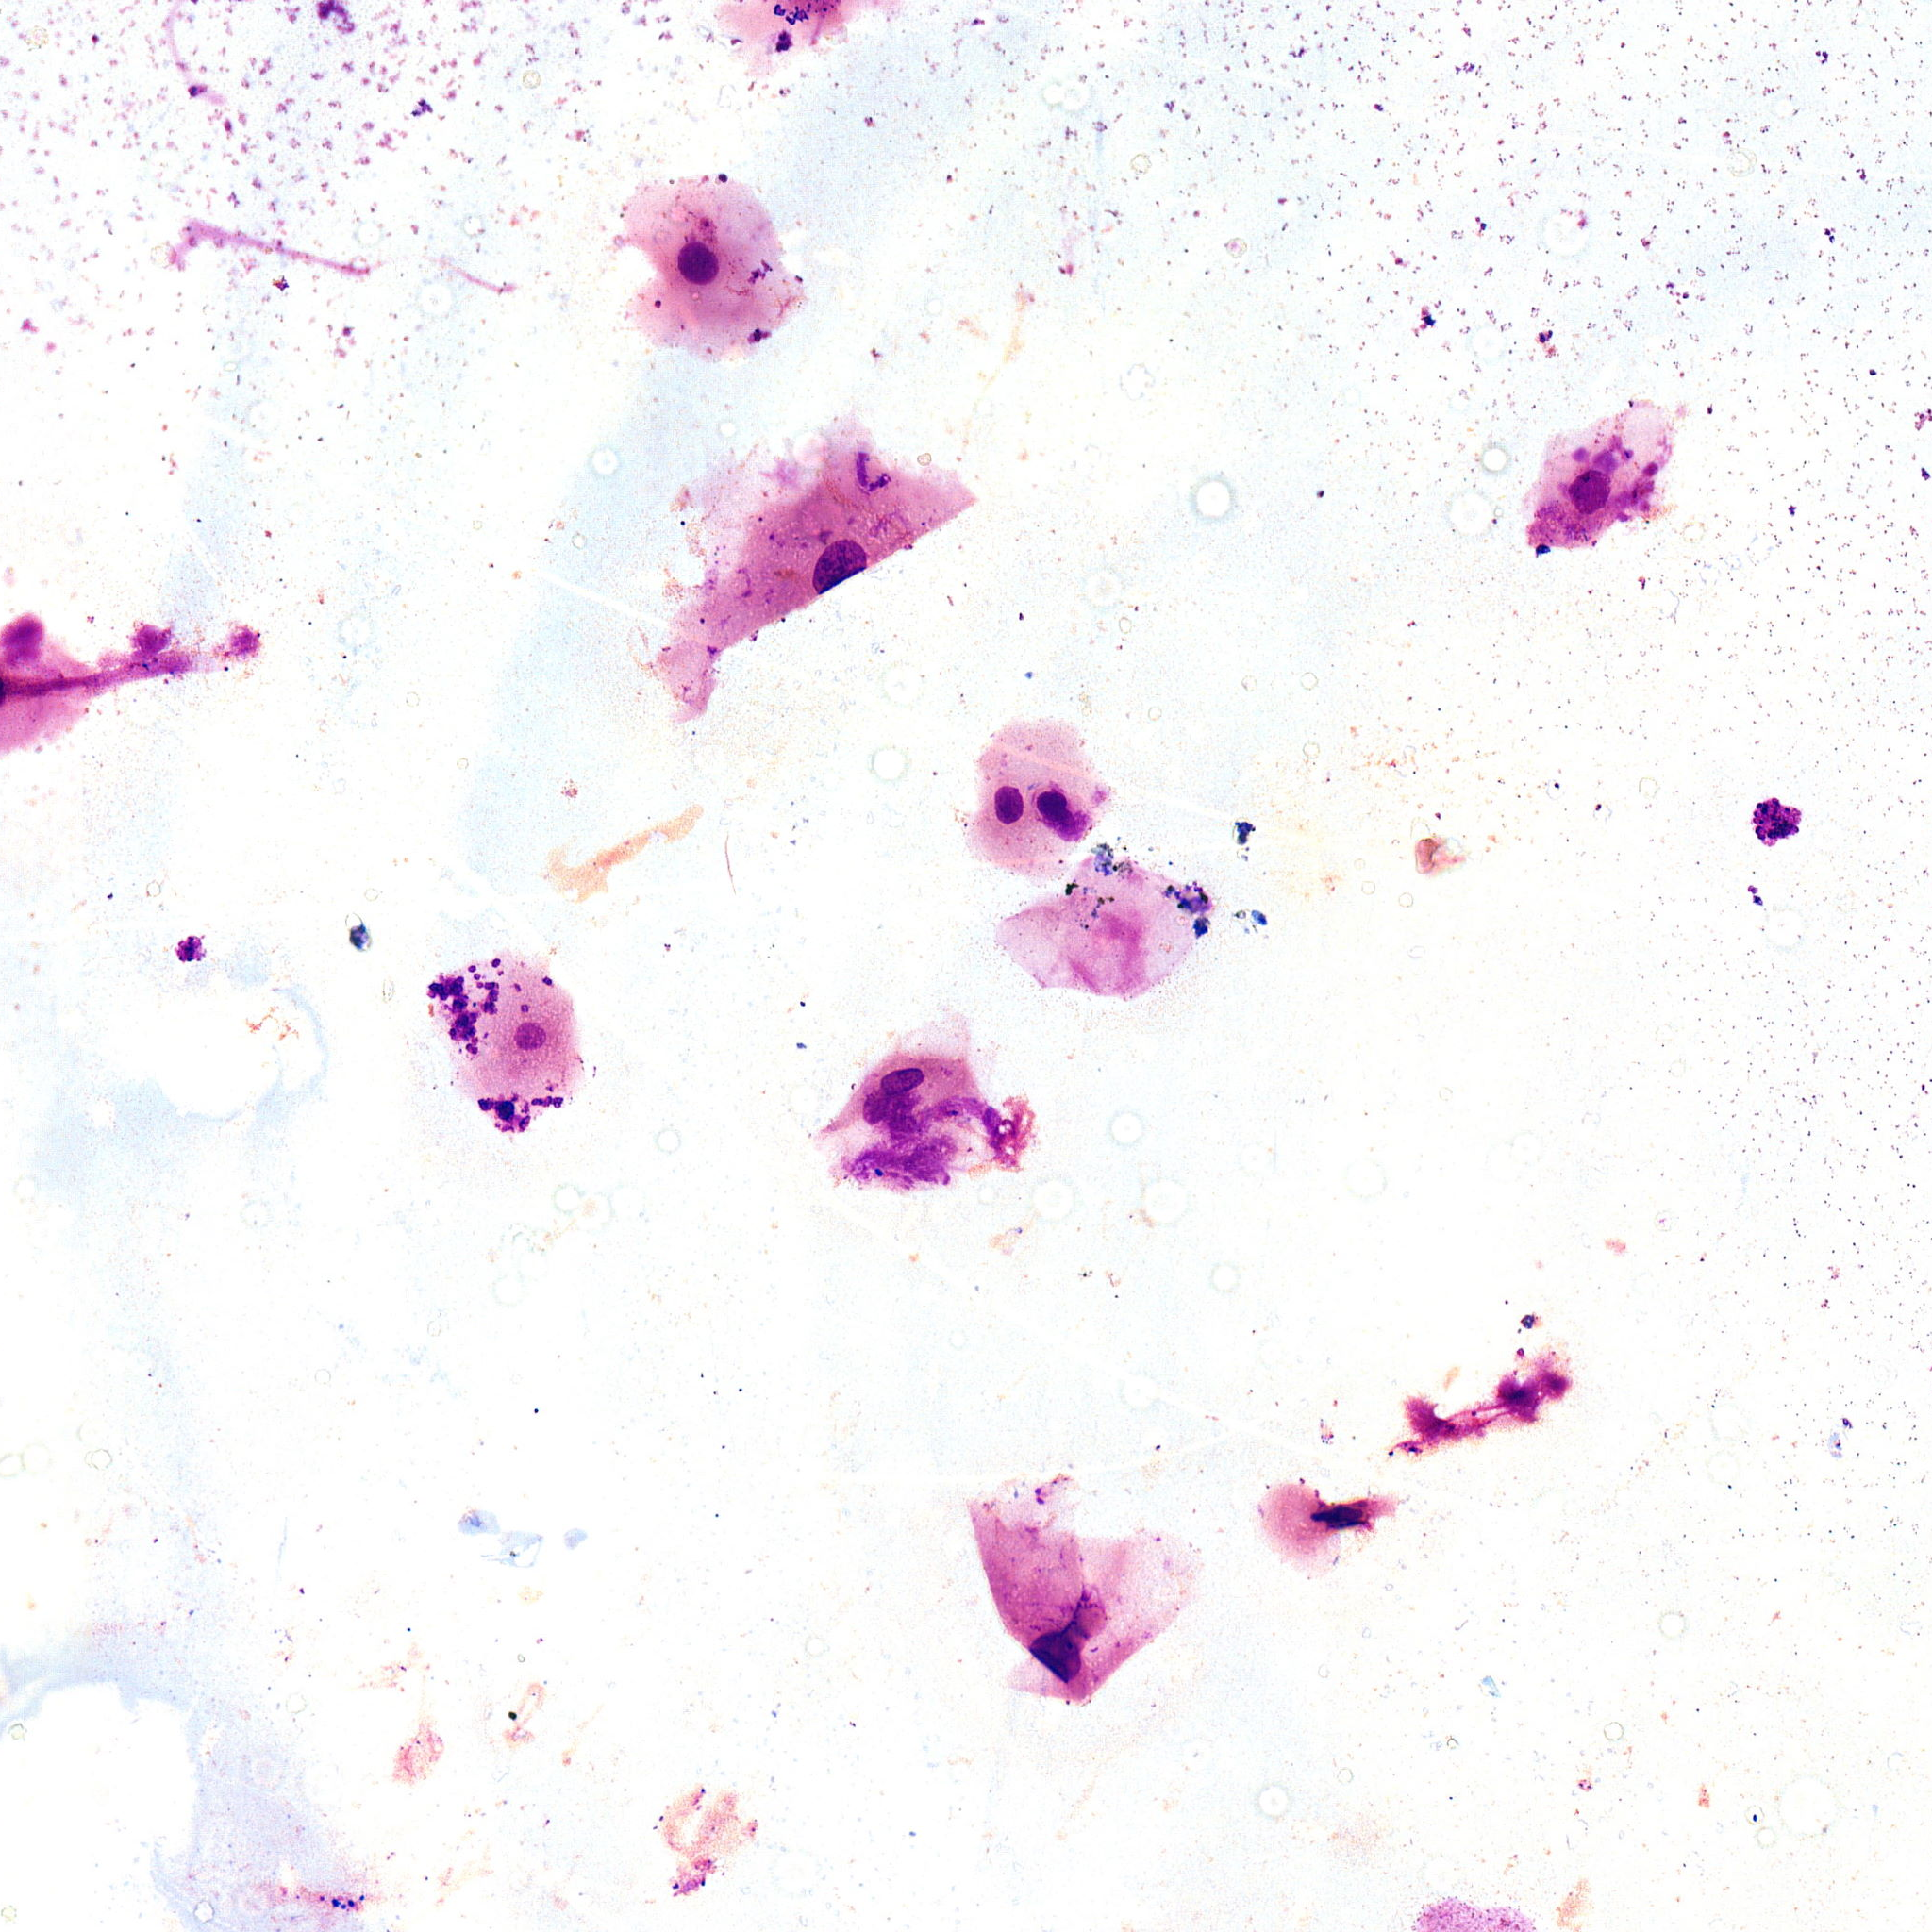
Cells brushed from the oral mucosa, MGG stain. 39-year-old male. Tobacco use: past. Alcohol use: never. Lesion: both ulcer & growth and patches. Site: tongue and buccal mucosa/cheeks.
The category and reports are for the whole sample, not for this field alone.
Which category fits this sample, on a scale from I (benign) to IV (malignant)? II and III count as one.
Category IV: malignant cells.
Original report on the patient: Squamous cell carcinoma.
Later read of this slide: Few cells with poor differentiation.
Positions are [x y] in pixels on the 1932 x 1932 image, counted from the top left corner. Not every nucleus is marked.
Nuclei: [697 264]; [1589 491]; [838 566]; [1008 805]; [529 1035]; [903 1081]